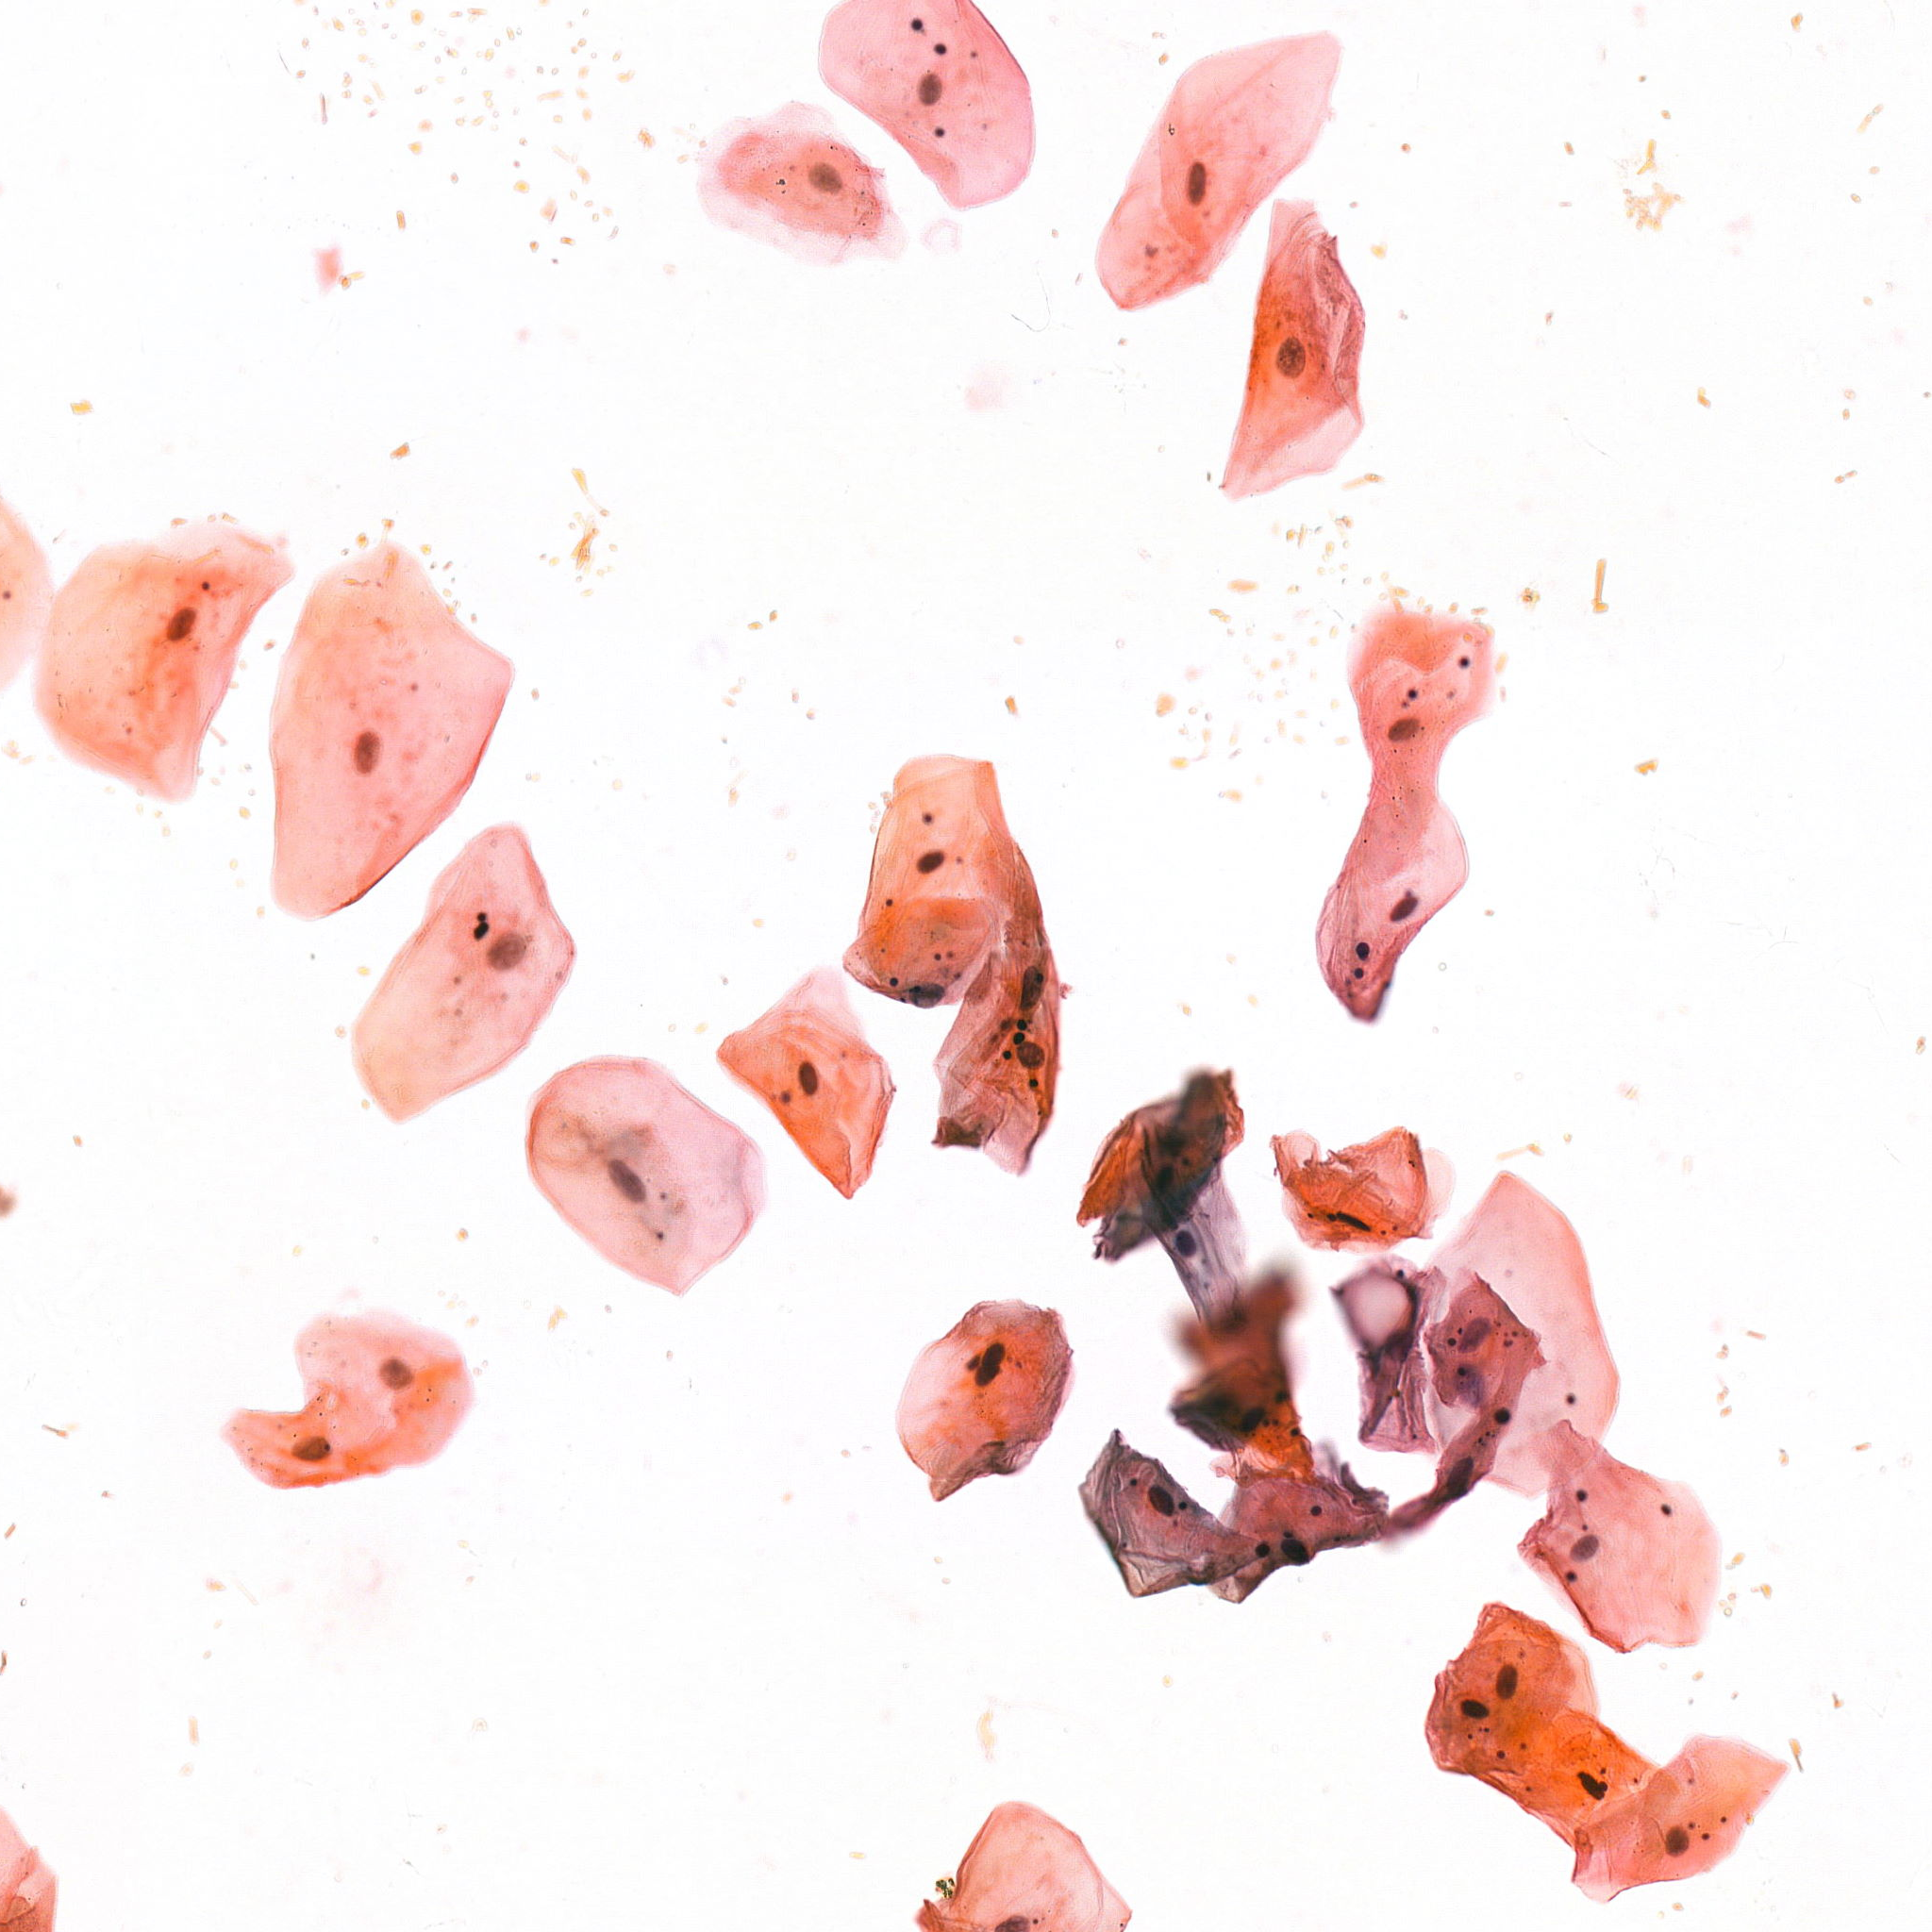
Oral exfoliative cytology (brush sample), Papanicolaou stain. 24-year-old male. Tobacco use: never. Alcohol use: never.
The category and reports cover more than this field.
Cytological category of the sample: I of IV, benign squamous cells without atypia.
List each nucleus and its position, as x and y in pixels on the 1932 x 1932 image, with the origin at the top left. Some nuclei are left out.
Nuclei: x=930, y=90; x=824, y=179; x=1197, y=184; x=1290, y=357; x=181, y=625; x=1405, y=729; x=367, y=752; x=931, y=862; x=1403, y=907; x=507, y=950; x=1033, y=988; x=1031, y=1056; x=808, y=1079; x=1166, y=1177; x=626, y=1183; x=1186, y=1243; x=1474, y=1336; x=989, y=1365; x=397, y=1374; x=1251, y=1419; x=309, y=1447; x=1460, y=1476; x=1161, y=1501; x=1294, y=1547; x=1585, y=1548; x=1507, y=1682; x=1474, y=1709; x=1678, y=1841; x=1013, y=1924
Patient's initial cytology report: Normal.
Review of this slide: Normal.